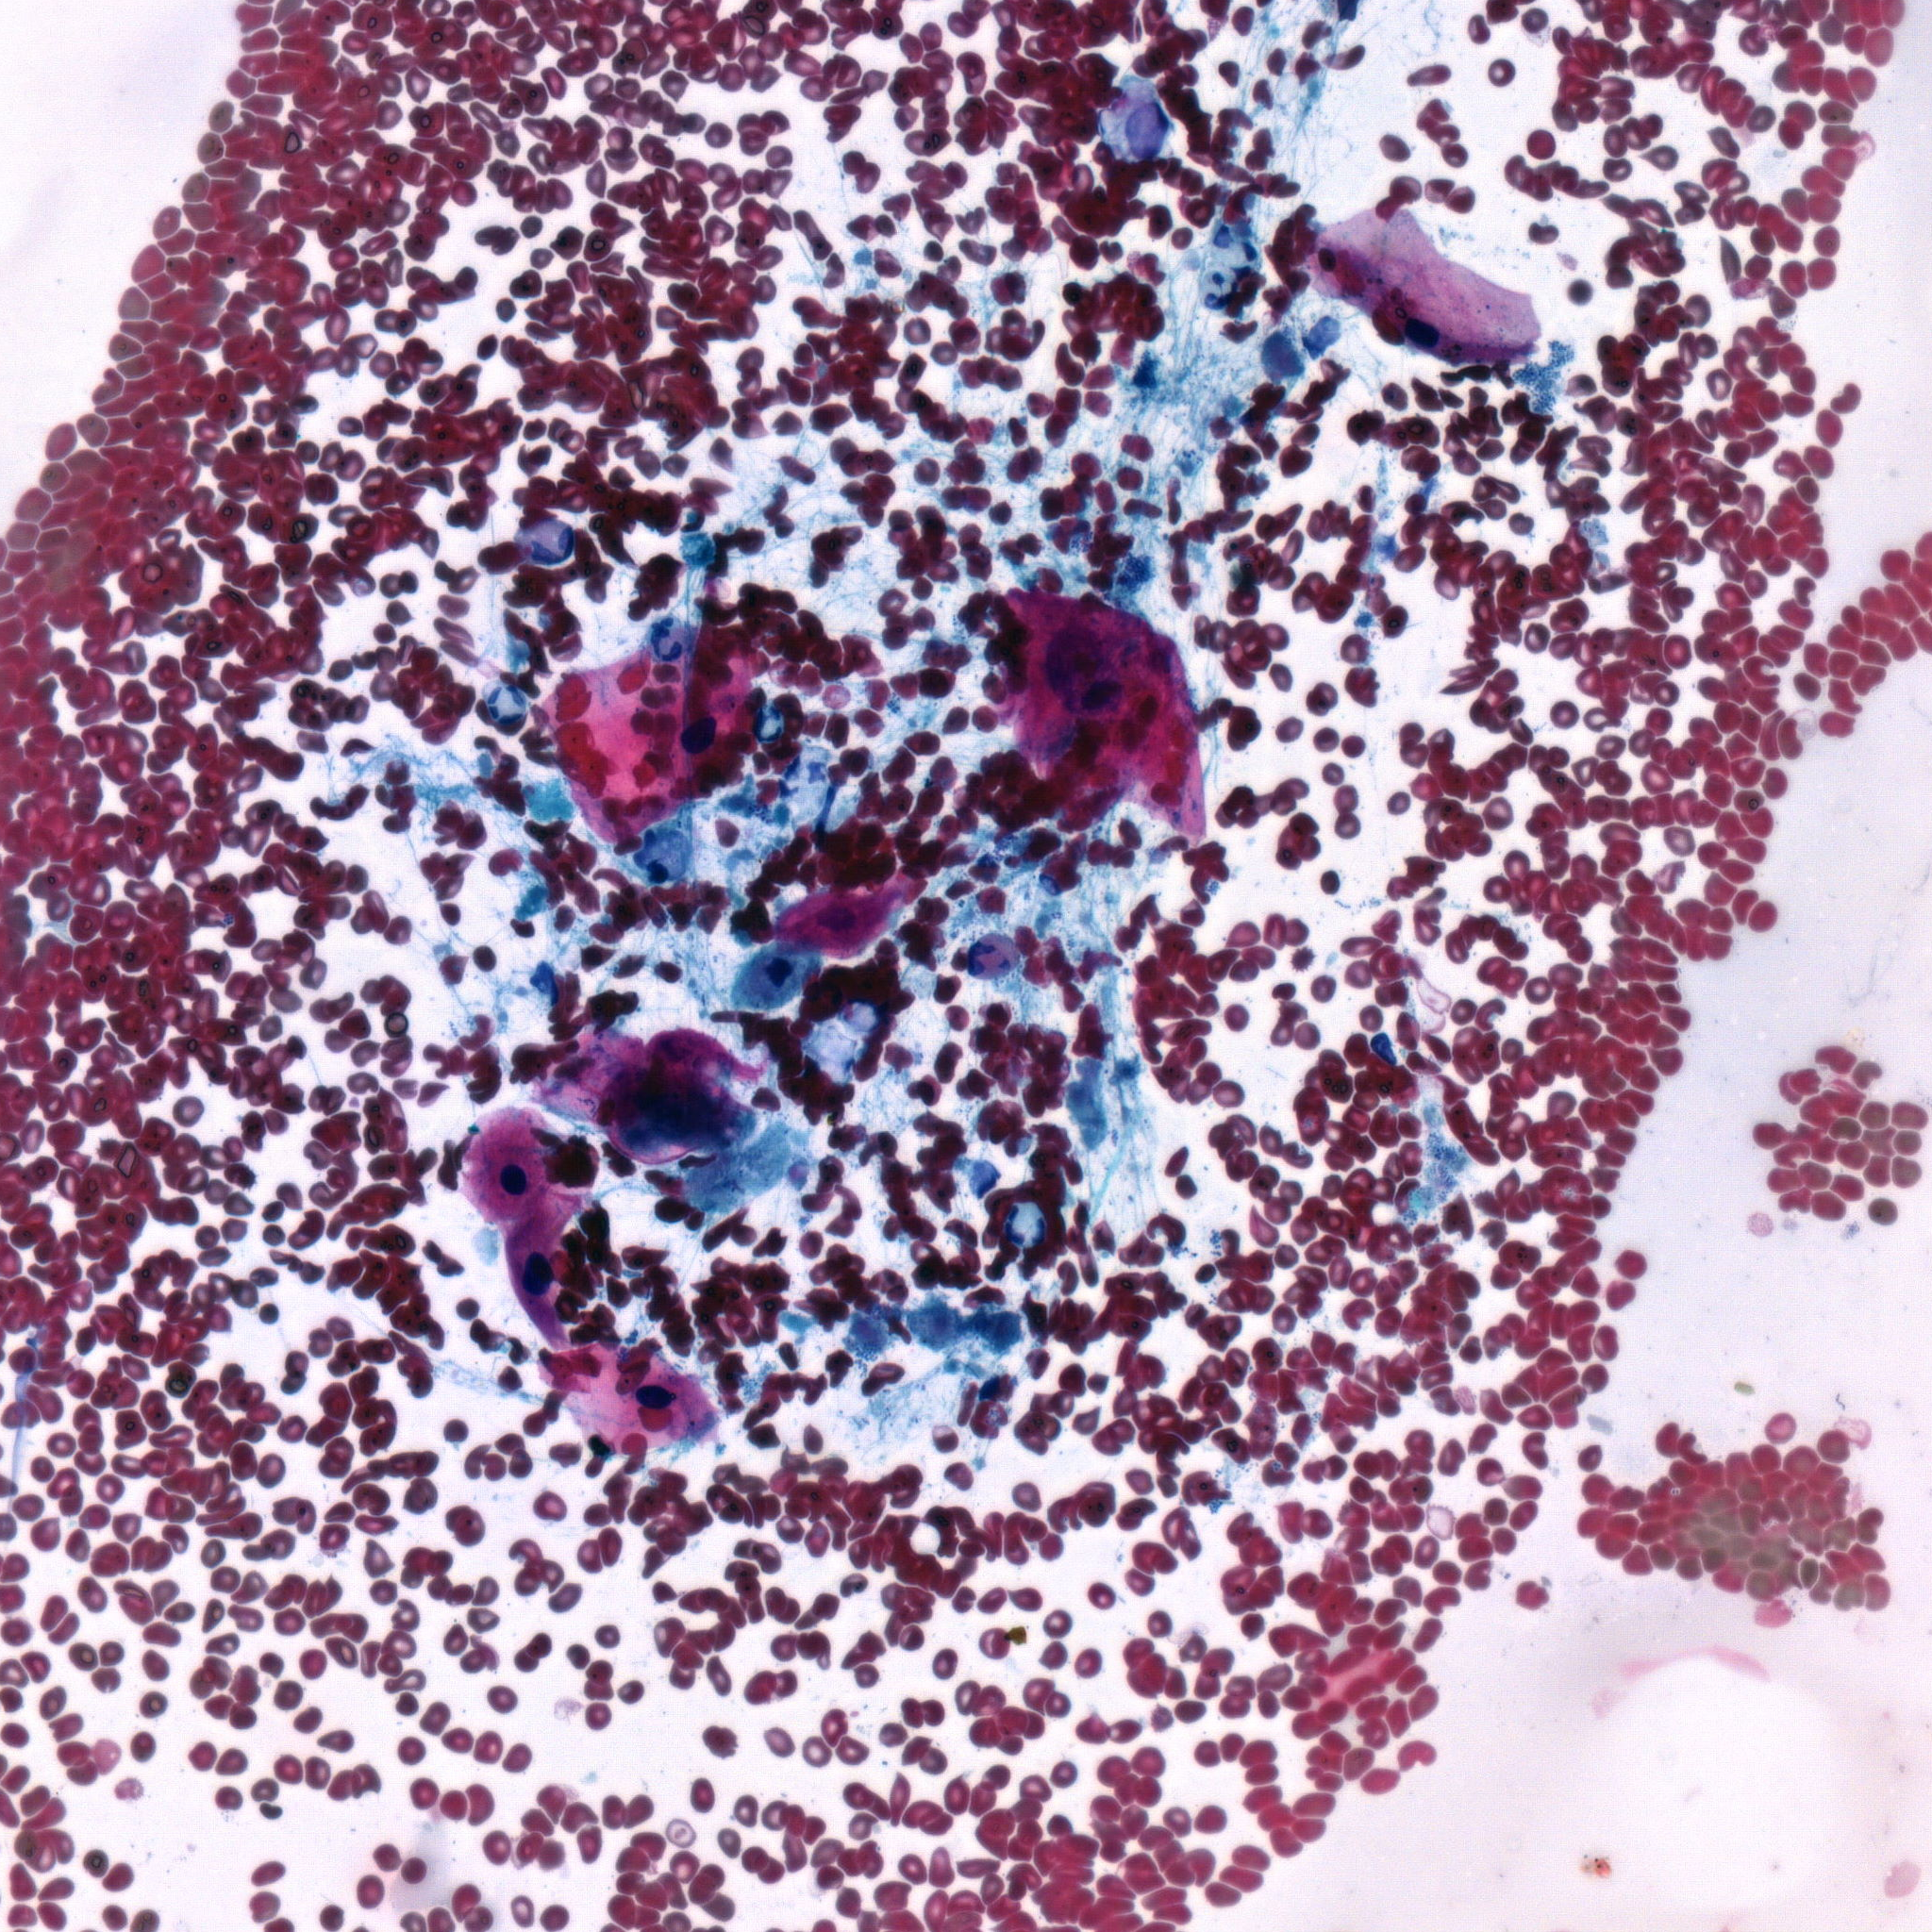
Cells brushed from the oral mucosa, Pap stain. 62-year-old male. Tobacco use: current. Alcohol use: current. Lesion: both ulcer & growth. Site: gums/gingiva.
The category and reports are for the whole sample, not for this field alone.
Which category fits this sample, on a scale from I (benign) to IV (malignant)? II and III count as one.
Category IV: malignant cells.
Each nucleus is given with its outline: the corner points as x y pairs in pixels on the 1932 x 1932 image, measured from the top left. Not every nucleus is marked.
1. Nucleus: [1127 116 1124 133 1130 155 1136 157 1139 160 1152 160 1159 155 1163 141 1168 132 1168 118 1156 102 1141 102 1137 104]
2. Nucleus: [1404 326 1404 336 1407 336 1421 347 1431 347 1438 342 1440 333 1431 325 1416 318 1407 318]
3. Nucleus: [1082 696 1084 708 1098 708 1116 694 1119 685 1113 680 1100 680 1089 687]
4. Nucleus: [680 736 681 744 687 752 691 754 701 752 713 742 715 720 712 717 696 718 690 722 690 724 682 730]
5. Nucleus: [816 915 818 927 841 931 851 929 857 924 856 914 846 906 827 905 820 908]
6. Nucleus: [764 967 768 979 776 987 781 986 785 978 792 971 792 965 786 958 780 957 774 957 771 962]
7. Nucleus: [500 1173 501 1186 508 1193 522 1194 525 1192 525 1174 522 1168 509 1164 504 1166]
8. Nucleus: [521 1267 521 1284 523 1289 539 1294 548 1288 553 1278 553 1272 548 1258 543 1254 536 1251 531 1252 525 1258 525 1265]
9. Nucleus: [635 1391 635 1397 641 1404 641 1407 660 1408 669 1405 672 1400 676 1398 675 1392 669 1391 669 1390 657 1385 644 1385]
Original report on the patient: Squamous cell carcinoma (malignant).
Later read of this slide: Few malignant cells; SCC.